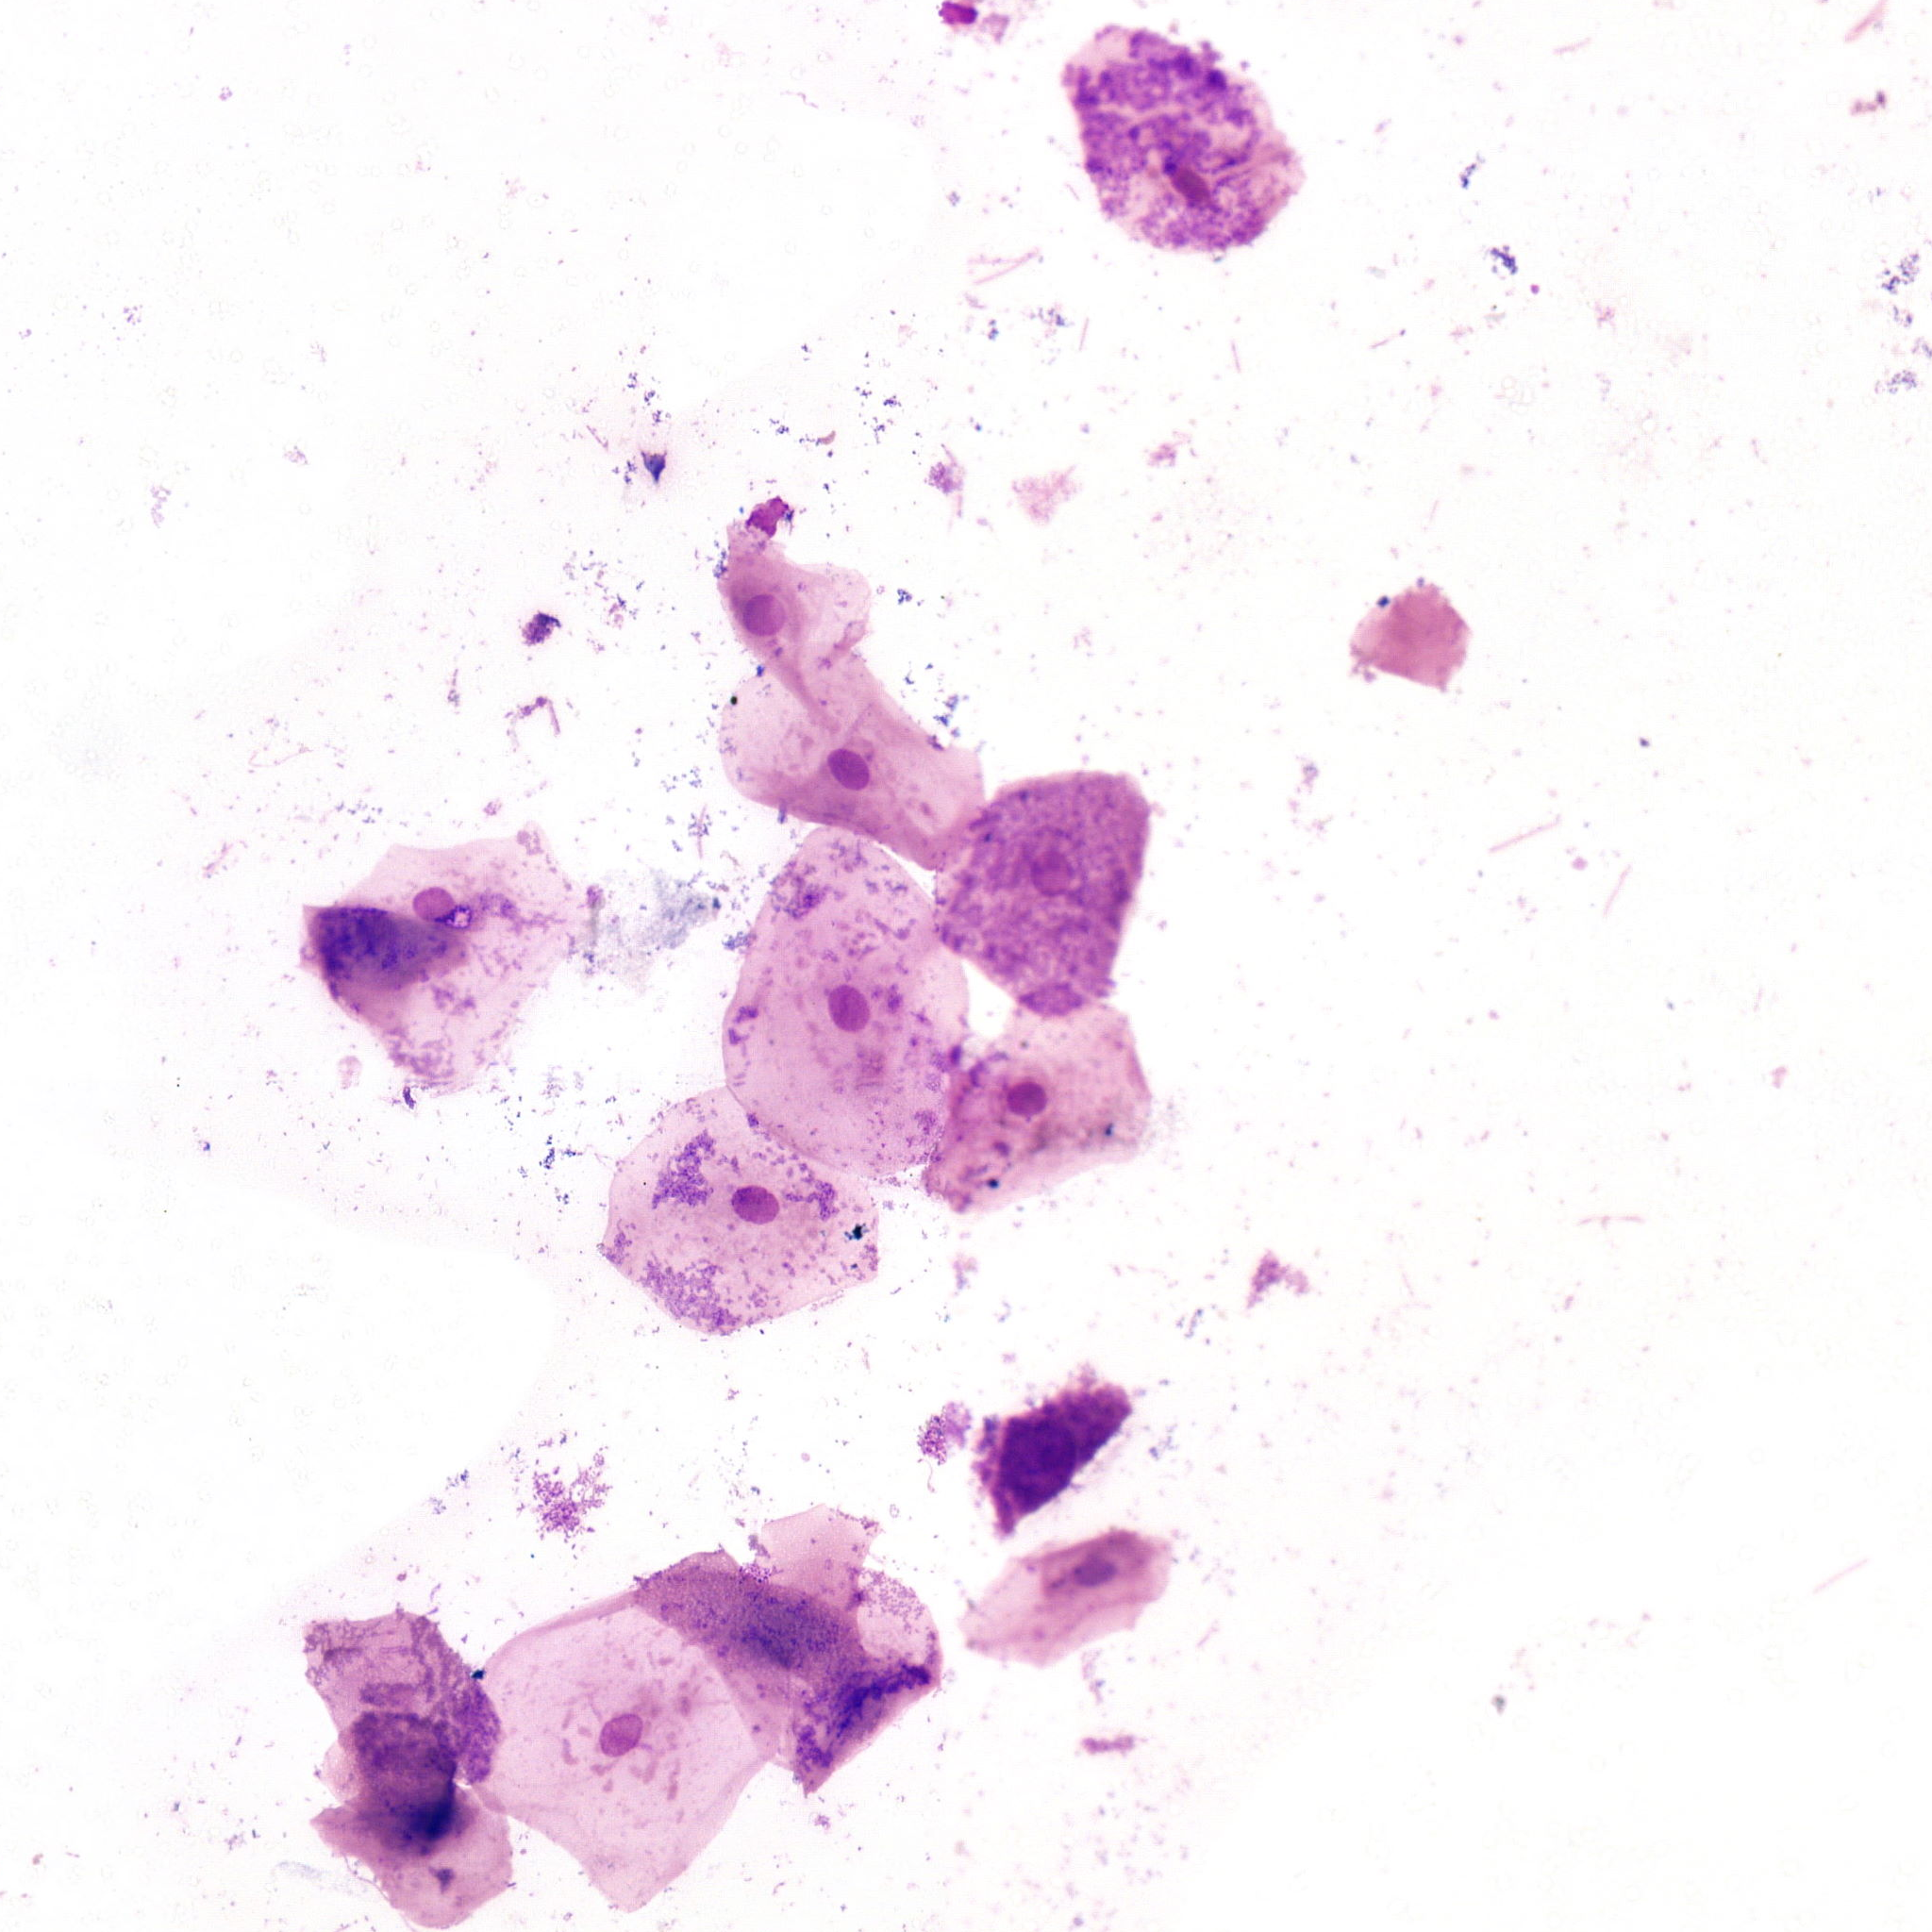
Oral exfoliative cytology (brush sample), MGG stain.
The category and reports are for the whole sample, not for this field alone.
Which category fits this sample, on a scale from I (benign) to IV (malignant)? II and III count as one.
Category I: normal or benign squamous epithelial cells, no cytological atypia.
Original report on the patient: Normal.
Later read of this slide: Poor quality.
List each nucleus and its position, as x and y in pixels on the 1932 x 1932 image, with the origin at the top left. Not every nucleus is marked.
Nuclei: x=1191, y=184; x=763, y=614; x=848, y=768; x=1051, y=872; x=432, y=903; x=848, y=1007; x=1026, y=1098; x=754, y=1204; x=1096, y=1573; x=620, y=1734